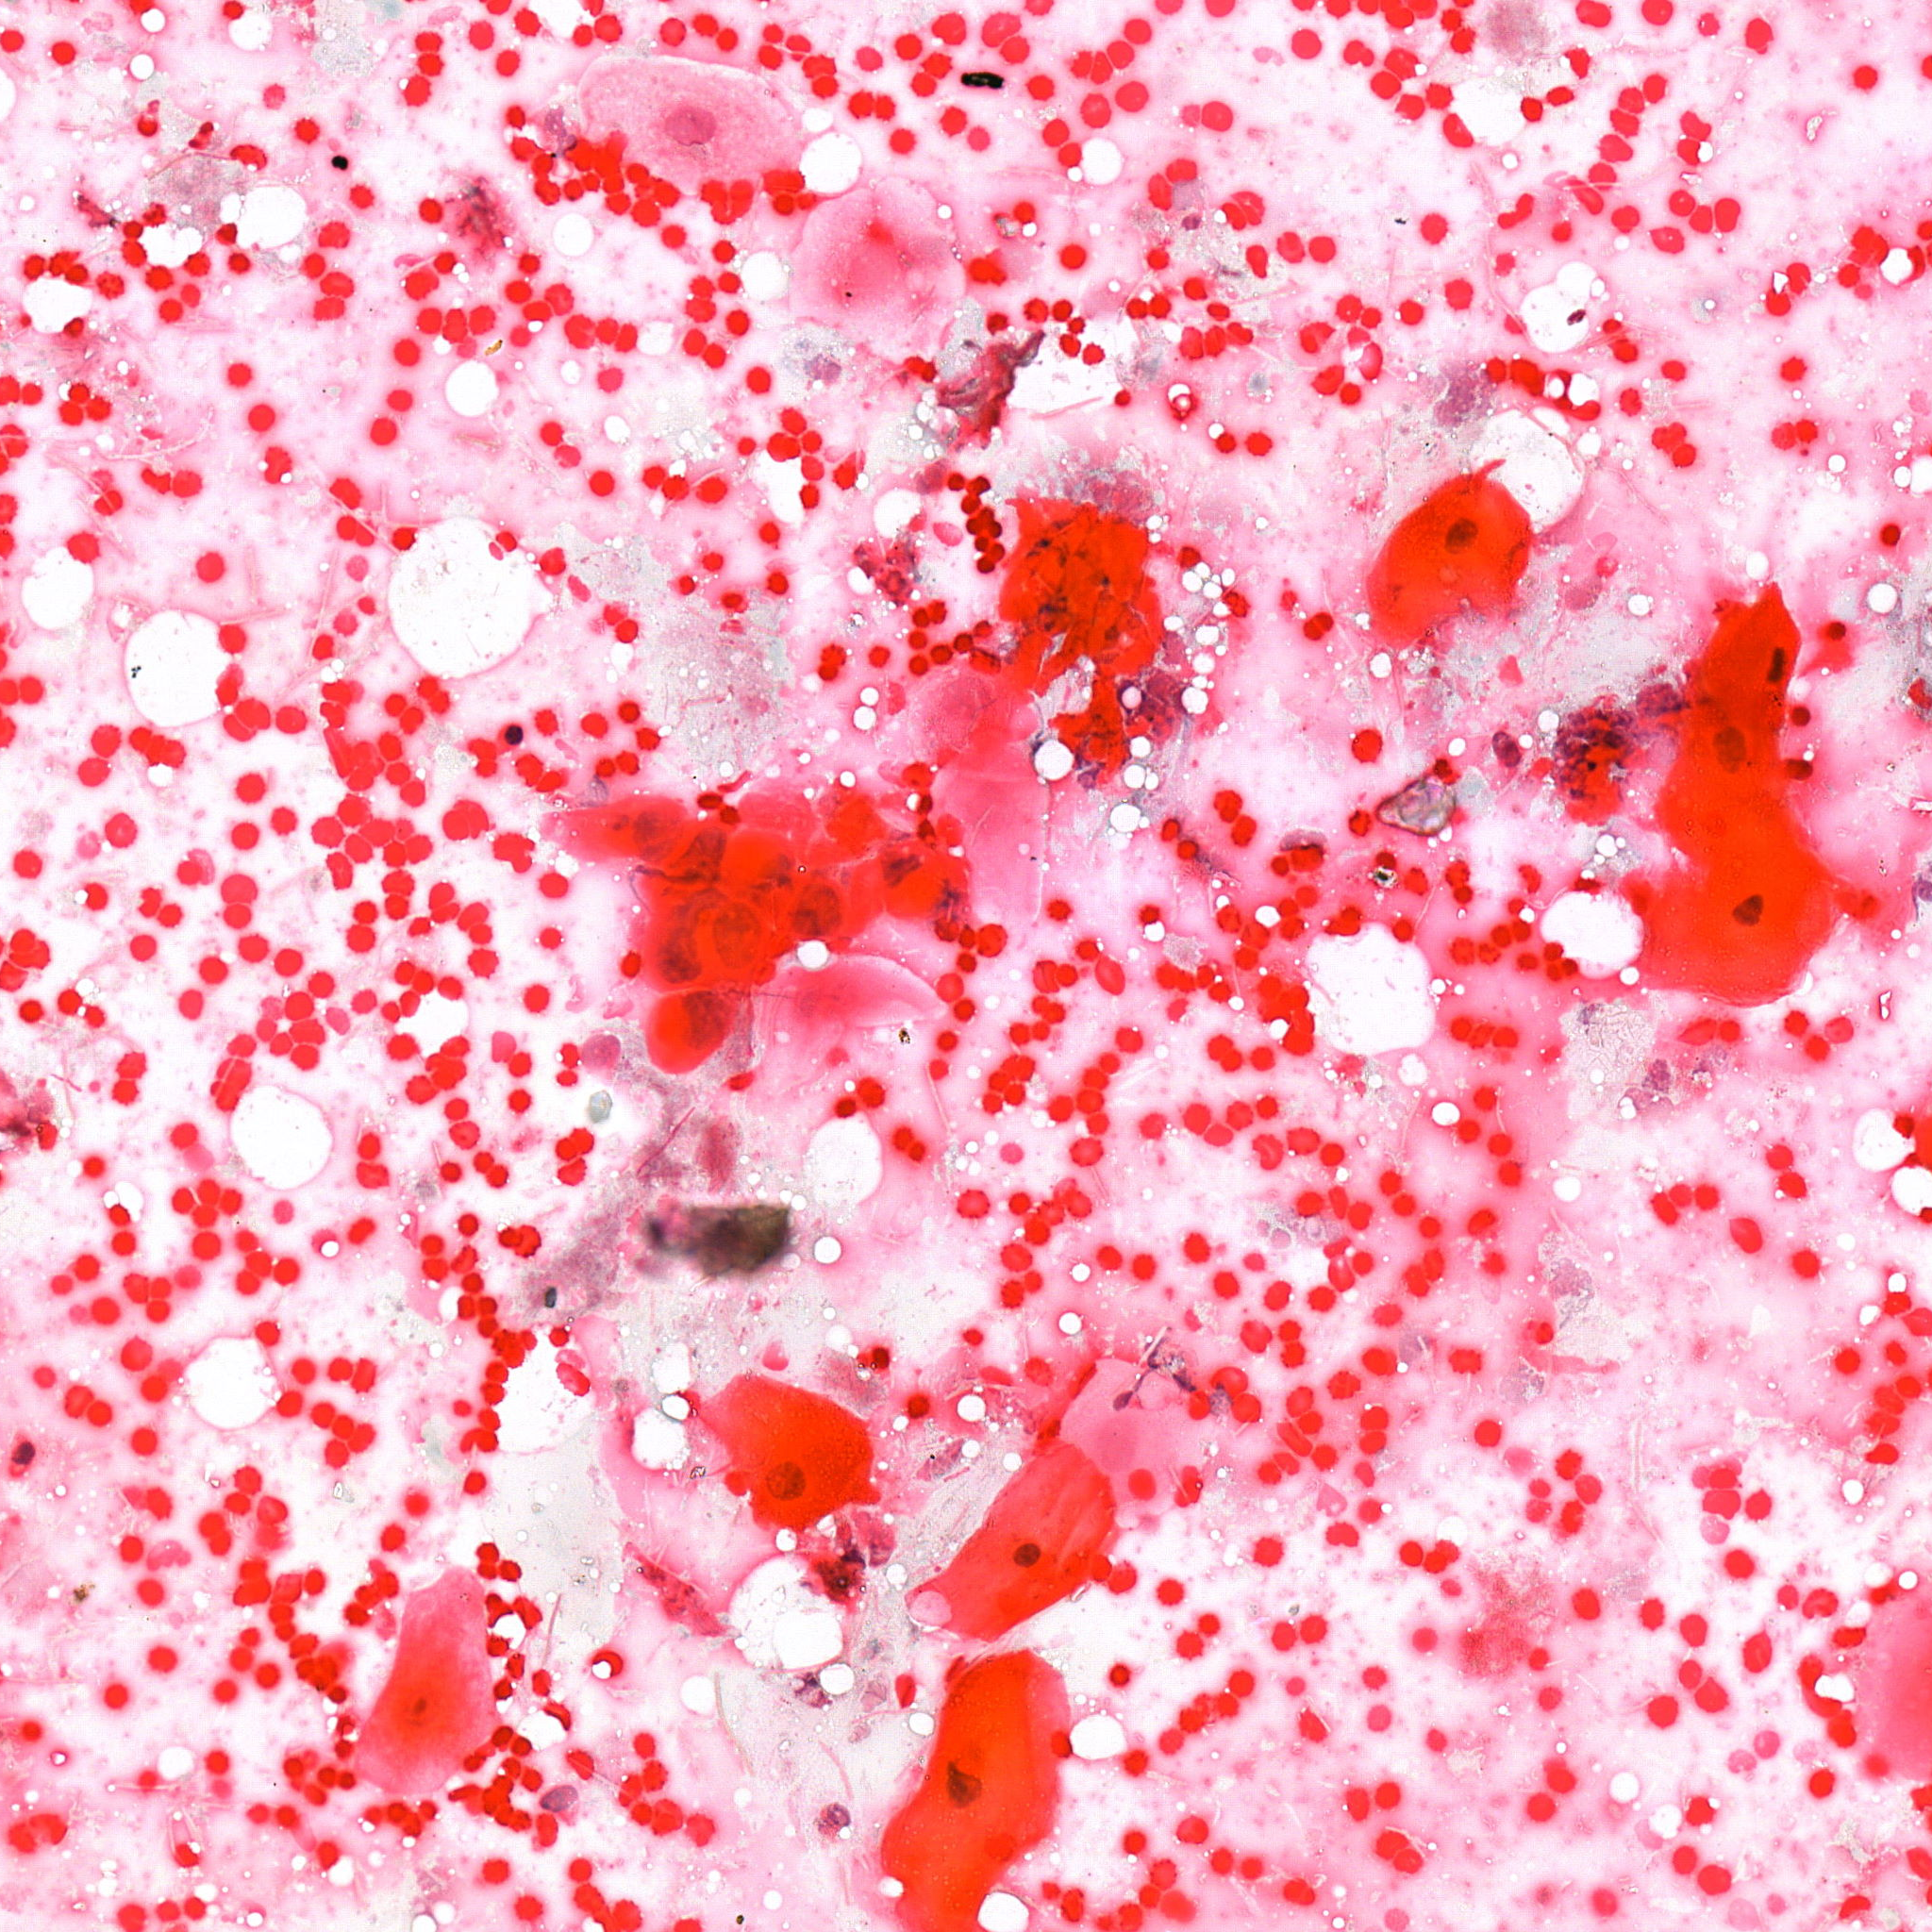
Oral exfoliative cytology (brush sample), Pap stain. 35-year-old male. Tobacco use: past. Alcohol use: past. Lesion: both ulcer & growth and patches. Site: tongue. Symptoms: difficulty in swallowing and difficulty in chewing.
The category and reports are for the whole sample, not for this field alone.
The sample was graded category IV on a scale from I to IV: malignant cells with marked atypia.
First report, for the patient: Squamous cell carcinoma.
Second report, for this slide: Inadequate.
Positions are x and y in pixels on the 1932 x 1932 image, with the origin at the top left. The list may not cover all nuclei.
Nuclei: x=1461, y=535; x=1730, y=748; x=658, y=836; x=705, y=854; x=815, y=910; x=1748, y=910; x=737, y=936; x=679, y=957; x=705, y=1020; x=785, y=1480; x=1027, y=1555; x=964, y=1784